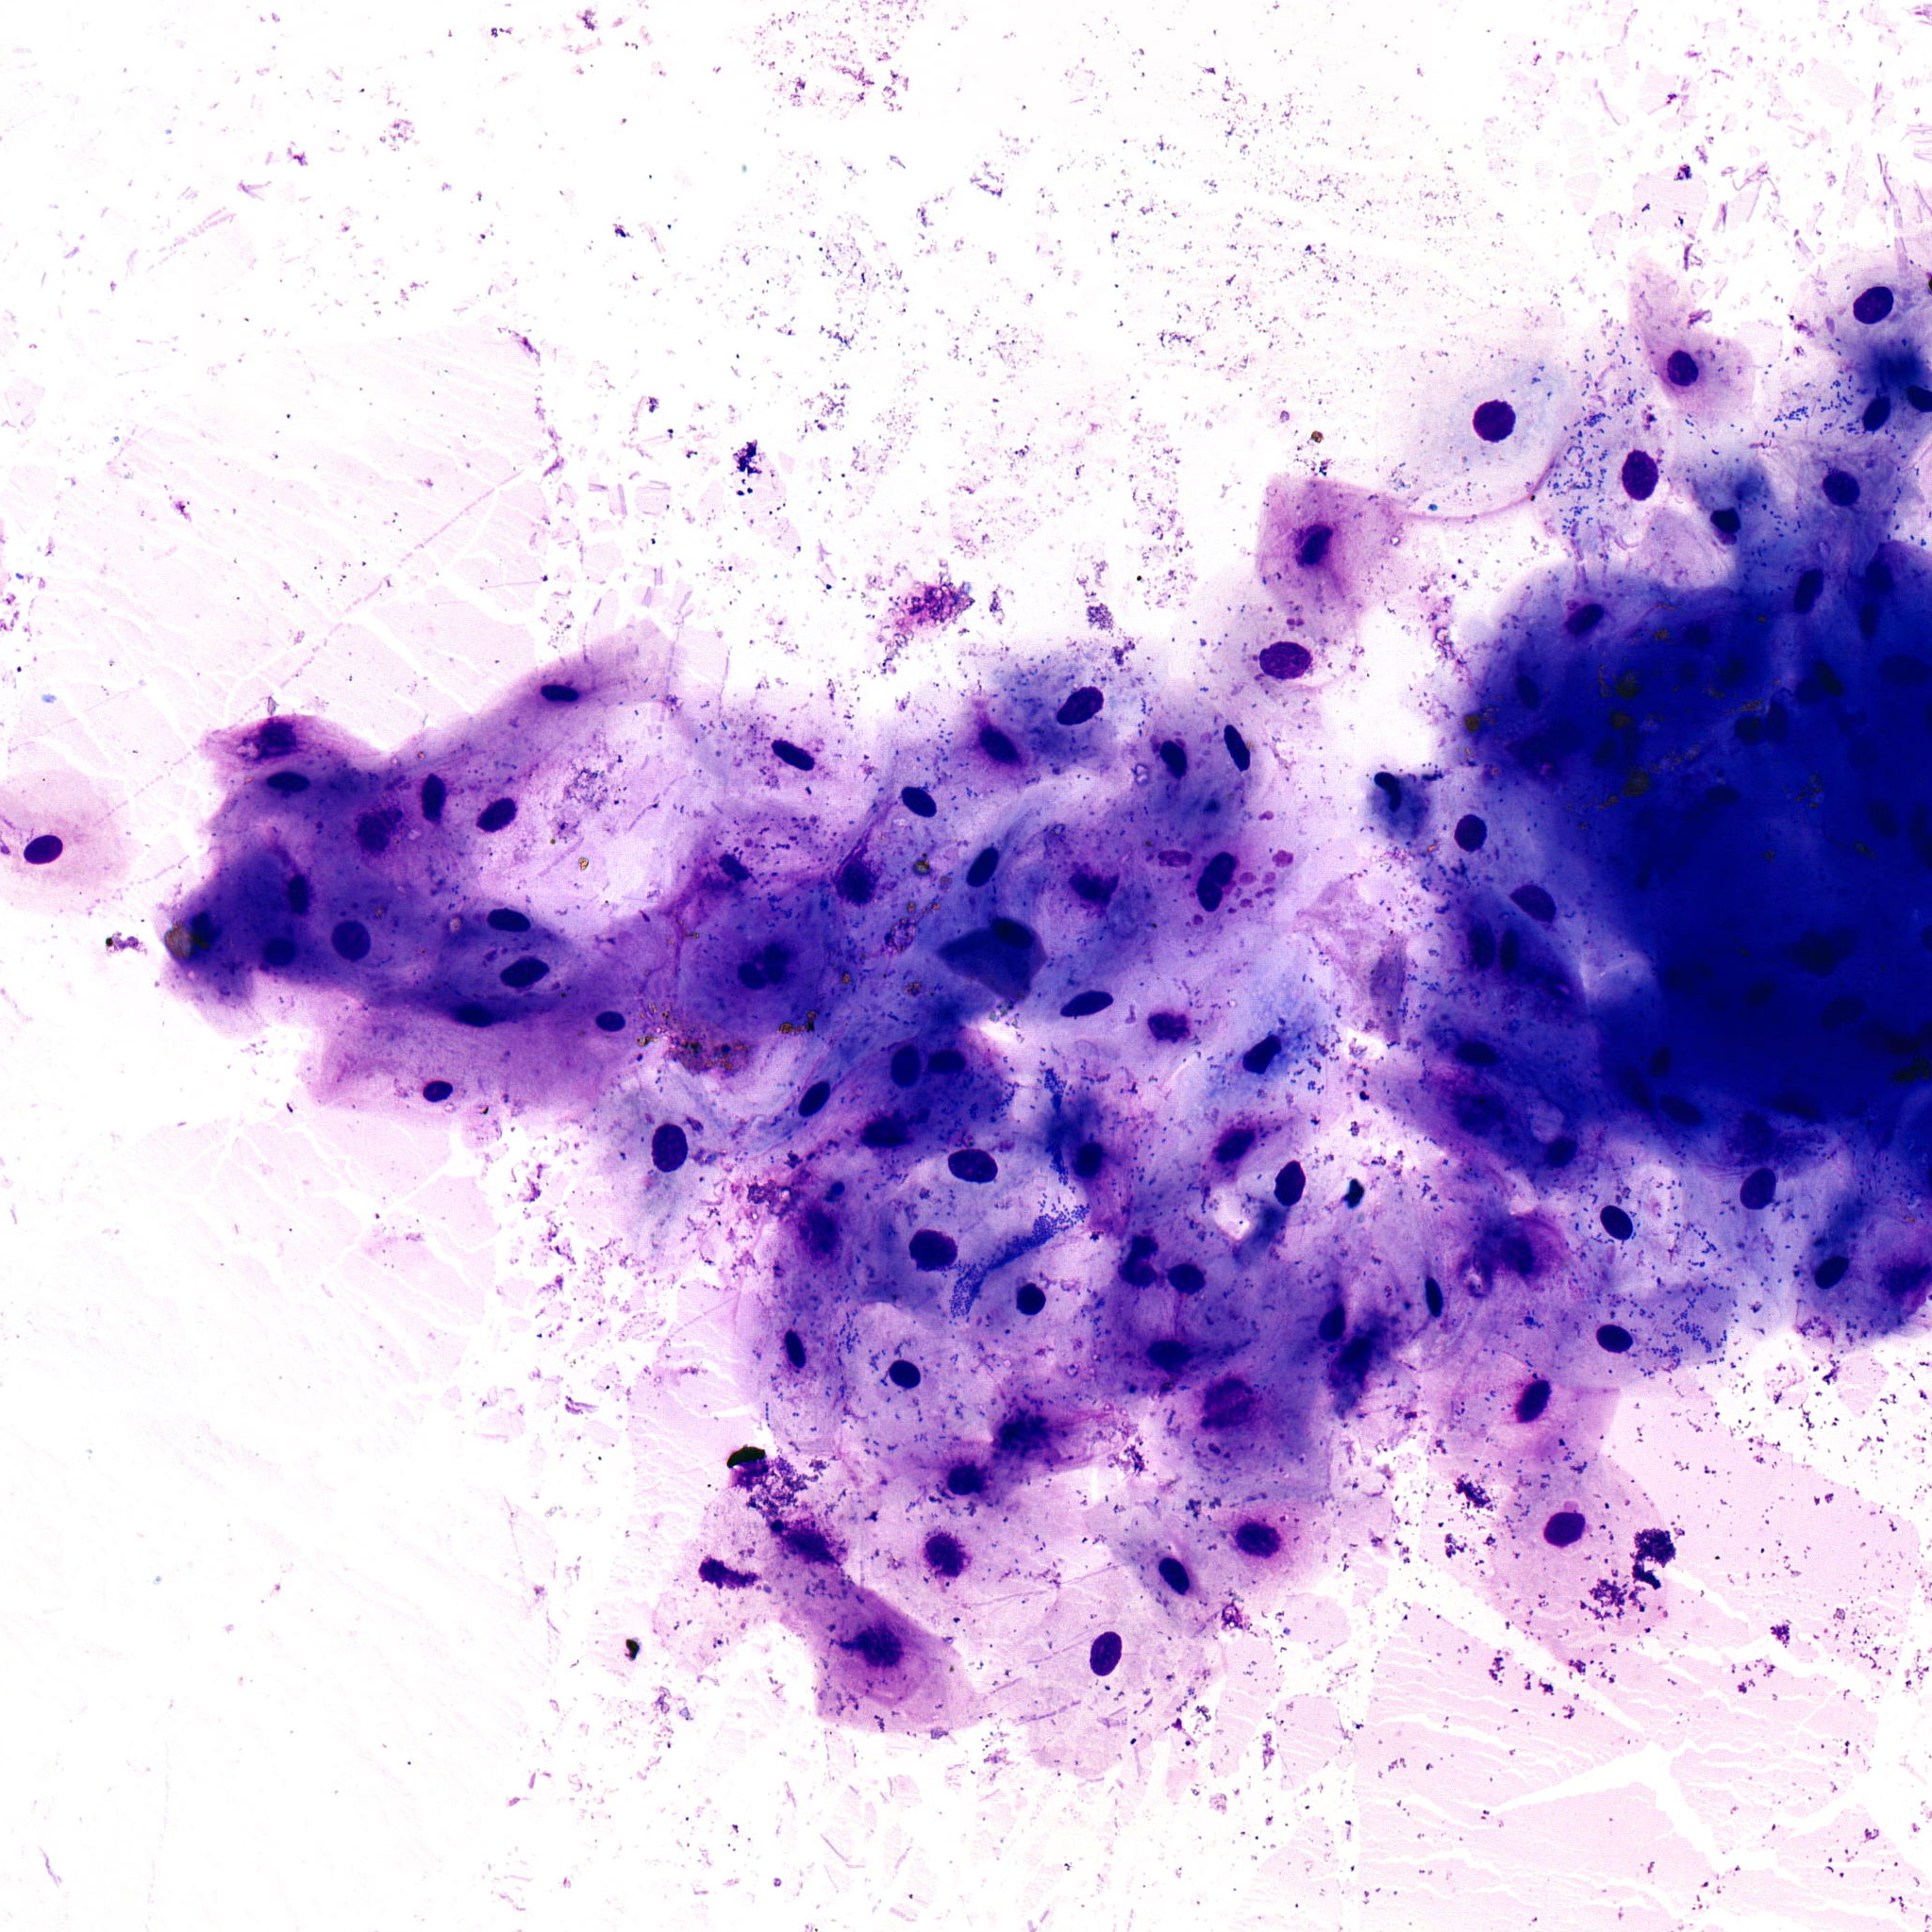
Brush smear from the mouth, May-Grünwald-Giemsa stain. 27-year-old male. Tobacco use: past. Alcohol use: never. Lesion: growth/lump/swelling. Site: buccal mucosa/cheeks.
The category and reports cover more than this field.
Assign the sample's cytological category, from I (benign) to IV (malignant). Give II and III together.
Category I: benign squamous cells without atypia.
Patient's initial cytology report: Normal.
Review of this slide: Normal.
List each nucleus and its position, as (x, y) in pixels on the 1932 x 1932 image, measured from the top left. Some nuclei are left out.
Nuclei: (1873, 305); (1682, 368); (1919, 399); (1877, 415); (1494, 420); (1640, 475); (1840, 488); (1314, 545); (1286, 659); (560, 693); (1080, 706); (276, 738); (998, 742); (1237, 748); (793, 754); (1172, 758); (287, 783); (433, 798); (918, 801); (497, 815); (379, 832); (1470, 833); (43, 849); (983, 866); (856, 878); (1217, 882); (298, 893); (1533, 903); (509, 921); (352, 941); (1481, 947); (525, 972); (753, 974); (1087, 1004); (610, 1021); (1476, 1053); (906, 1066); (438, 1091); (814, 1099); (1681, 1110); (1235, 1145); (670, 1147); (1089, 1159); (972, 1165); (1290, 1183); (1757, 1188); (1617, 1223); (933, 1250); (1516, 1256); (1831, 1272); (1186, 1278); (1434, 1296); (1031, 1299); (1332, 1322); (1614, 1338); (794, 1350); (1169, 1357); (904, 1374); (1532, 1399); (966, 1479); (1565, 1528); (1257, 1538); (946, 1555); (1174, 1575); (881, 1648); (1106, 1653)